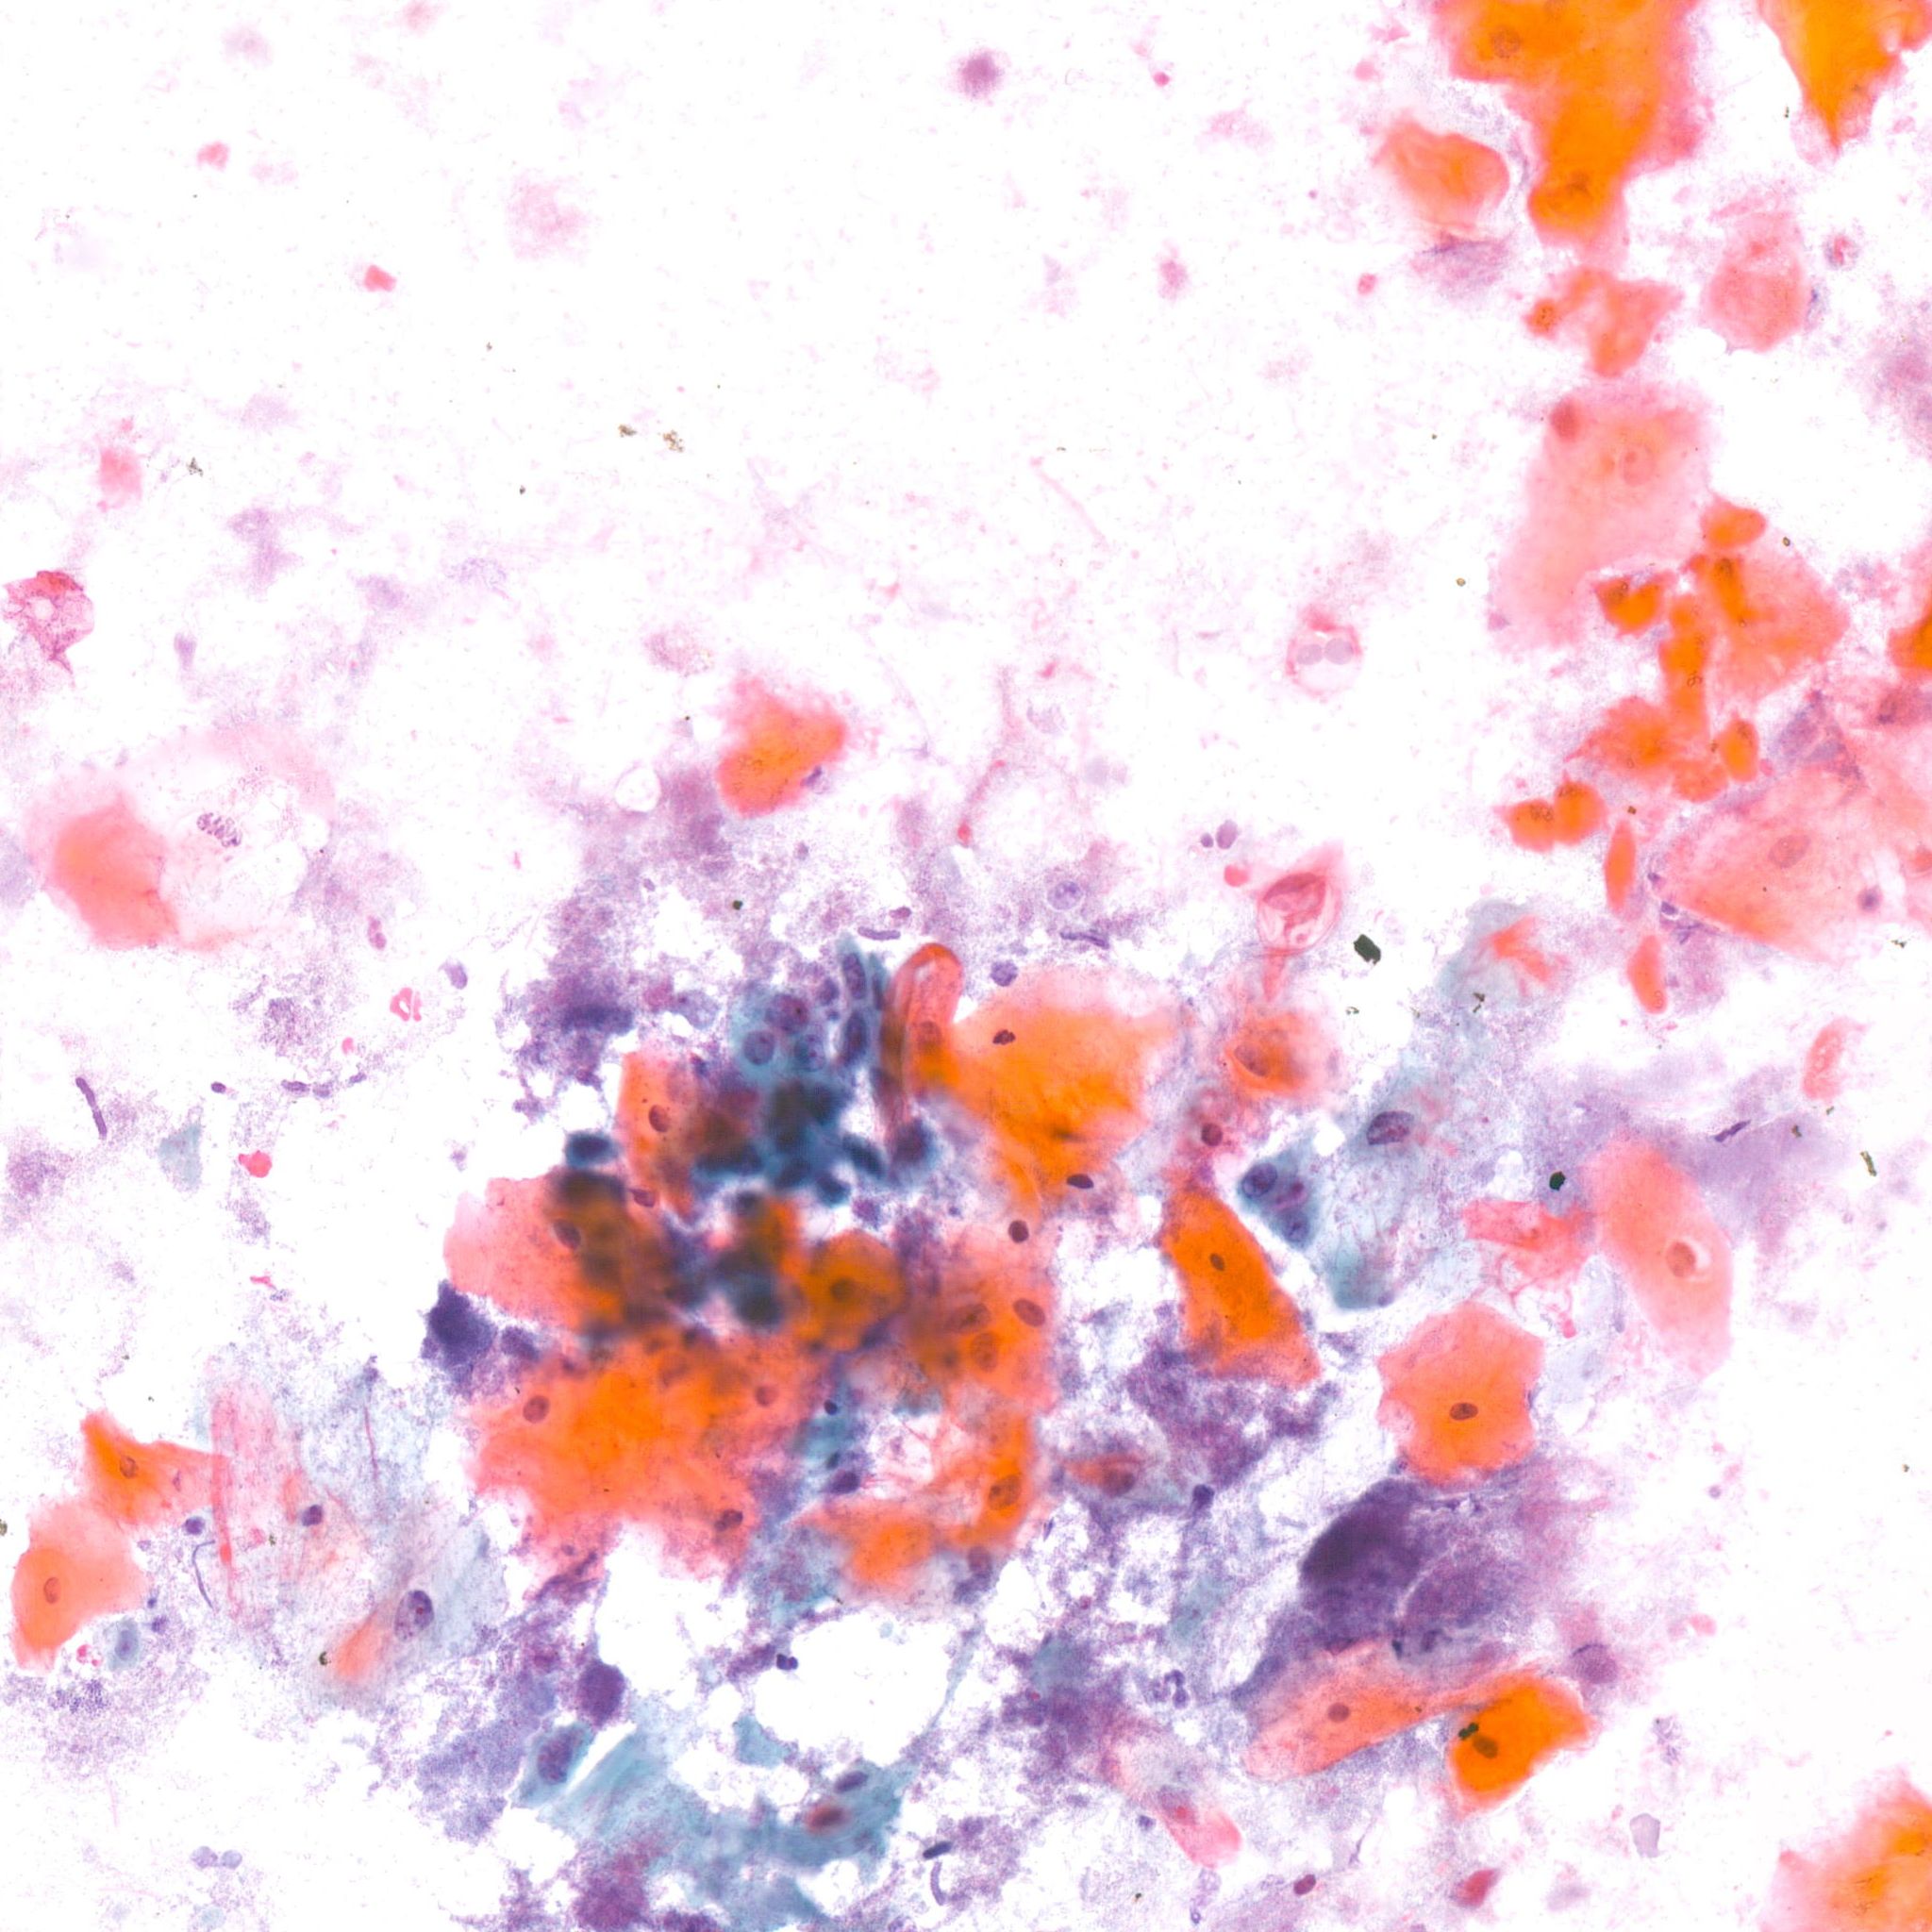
Oral exfoliative cytology (brush sample), Papanicolaou stain.
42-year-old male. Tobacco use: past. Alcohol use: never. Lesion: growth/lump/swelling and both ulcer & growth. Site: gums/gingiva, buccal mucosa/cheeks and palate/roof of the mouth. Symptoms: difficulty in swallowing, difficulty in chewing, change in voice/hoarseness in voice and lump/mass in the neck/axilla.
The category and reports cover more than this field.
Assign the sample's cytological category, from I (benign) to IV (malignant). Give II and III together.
Category II or III: changes from mild to suspicious, short of a definite malignant diagnosis.
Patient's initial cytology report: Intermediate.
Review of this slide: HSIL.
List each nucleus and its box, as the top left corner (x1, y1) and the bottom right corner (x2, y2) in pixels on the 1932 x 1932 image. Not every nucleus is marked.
Nuclei: x1=1769, y1=833, x2=1810, y2=869; x1=841, y1=952, x2=868, y2=996; x1=766, y1=993, x2=807, y2=1038; x1=836, y1=1013, x2=871, y2=1068; x1=741, y1=1030, x2=775, y2=1064; x1=795, y1=1034, x2=826, y2=1073; x1=1230, y1=1045, x2=1270, y2=1076; x1=773, y1=1084, x2=806, y2=1150; x1=647, y1=1106, x2=672, y2=1133; x1=1366, y1=1112, x2=1414, y2=1148; x1=1201, y1=1124, x2=1222, y2=1146; x1=1240, y1=1161, x2=1279, y2=1199; x1=1067, y1=1174, x2=1094, y2=1189; x1=1008, y1=1220, x2=1029, y2=1242; x1=553, y1=1221, x2=581, y2=1249; x1=1665, y1=1241, x2=1698, y2=1277; x1=1210, y1=1254, x2=1225, y2=1271; x1=581, y1=1254, x2=623, y2=1290; x1=829, y1=1278, x2=861, y2=1304; x1=1012, y1=1298, x2=1046, y2=1327; x1=964, y1=1304, x2=991, y2=1330; x1=968, y1=1331, x2=998, y2=1372; x1=523, y1=1395, x2=549, y2=1423; x1=1449, y1=1402, x2=1477, y2=1421; x1=119, y1=1457, x2=139, y2=1479; x1=1102, y1=1464, x2=1136, y2=1495; x1=987, y1=1474, x2=1022, y2=1511; x1=44, y1=1578, x2=59, y2=1603; x1=391, y1=1590, x2=433, y2=1648; x1=577, y1=1662, x2=626, y2=1726; x1=1327, y1=1702, x2=1350, y2=1723; x1=1475, y1=1735, x2=1499, y2=1758; x1=537, y1=1739, x2=573, y2=1785; x1=803, y1=1805, x2=850, y2=1833